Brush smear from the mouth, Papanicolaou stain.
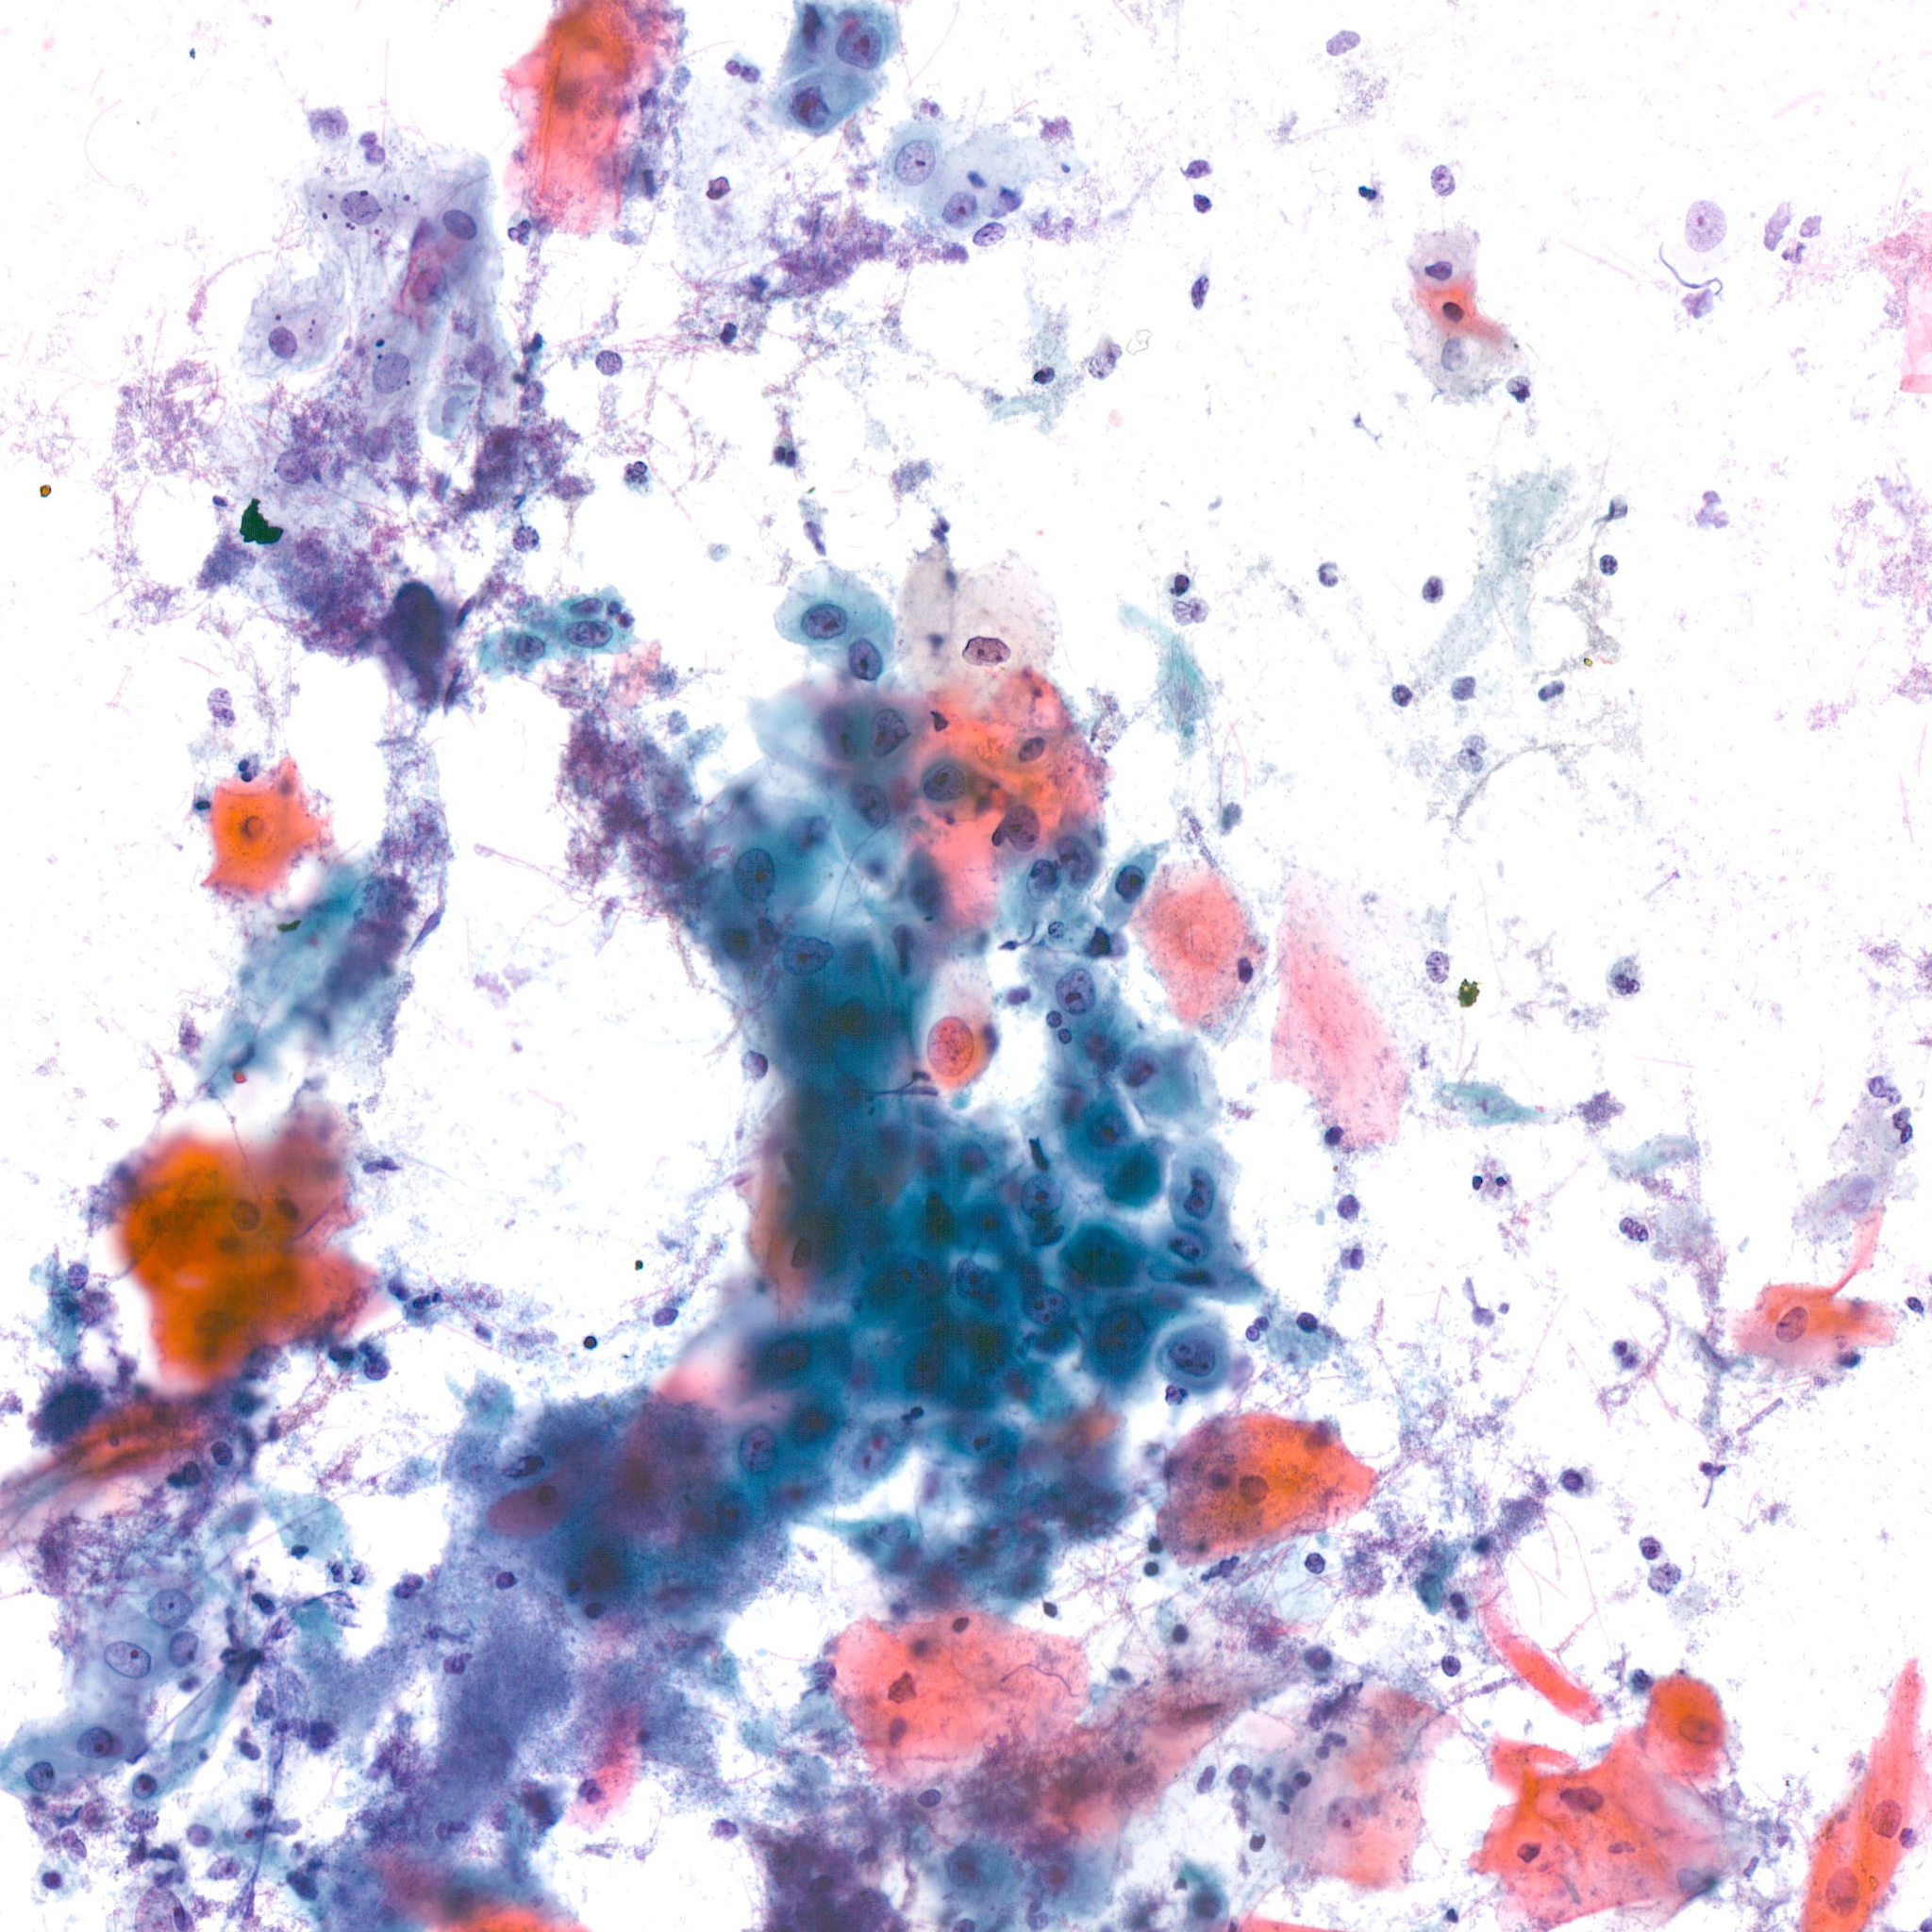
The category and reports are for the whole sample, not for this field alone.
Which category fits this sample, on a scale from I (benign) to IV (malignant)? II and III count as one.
Category II or III: changes from mild to suspicious, short of a definite malignant diagnosis.
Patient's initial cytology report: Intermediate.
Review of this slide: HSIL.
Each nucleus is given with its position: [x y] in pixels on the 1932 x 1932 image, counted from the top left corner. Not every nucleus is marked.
Nuclei: [809 28]; [858 45]; [811 106]; [914 162]; [360 207]; [959 208]; [459 225]; [1438 270]; [428 284]; [1453 312]; [283 342]; [1454 354]; [479 362]; [391 372]; [379 445]; [295 466]; [585 607]; [824 622]; [588 634]; [530 649]; [866 660]; [839 734]; [890 737]; [1032 749]; [943 784]; [872 808]; [252 827]; [1016 828]; [1074 860]; [754 877]; [1044 882]; [1129 884]; [769 940]; [1098 941]; [737 945]; [809 956]; [1075 991]; [950 1046]; [1101 1055]; [1141 1074]; [1201 1191]; [1040 1196]; [287 1209]; [246 1216]; [236 1246]; [1187 1248]; [1101 1255]; [78 1277]; [897 1277]; [190 1281]; [978 1282]; [398 1290]; [1048 1308]; [1791 1324]; [483 1331]; [1124 1332]; [785 1355]; [1192 1357]; [924 1369]; [1176 1394]; [757 1449]; [222 1454]; [186 1473]; [1220 1481]; [1254 1489]; [672 1596]; [171 1607]; [183 1648]; [127 1660]; [901 1688]; [898 1731]; [1700 1732]; [100 1742]; [40 1776]; [144 1785]; [592 1790]; [1582 1799]; [1889 1819]; [256 1825]; [200 1835]; [1529 1852]; [964 1866]; [1695 1884]; [1840 1894]; [183 1917]